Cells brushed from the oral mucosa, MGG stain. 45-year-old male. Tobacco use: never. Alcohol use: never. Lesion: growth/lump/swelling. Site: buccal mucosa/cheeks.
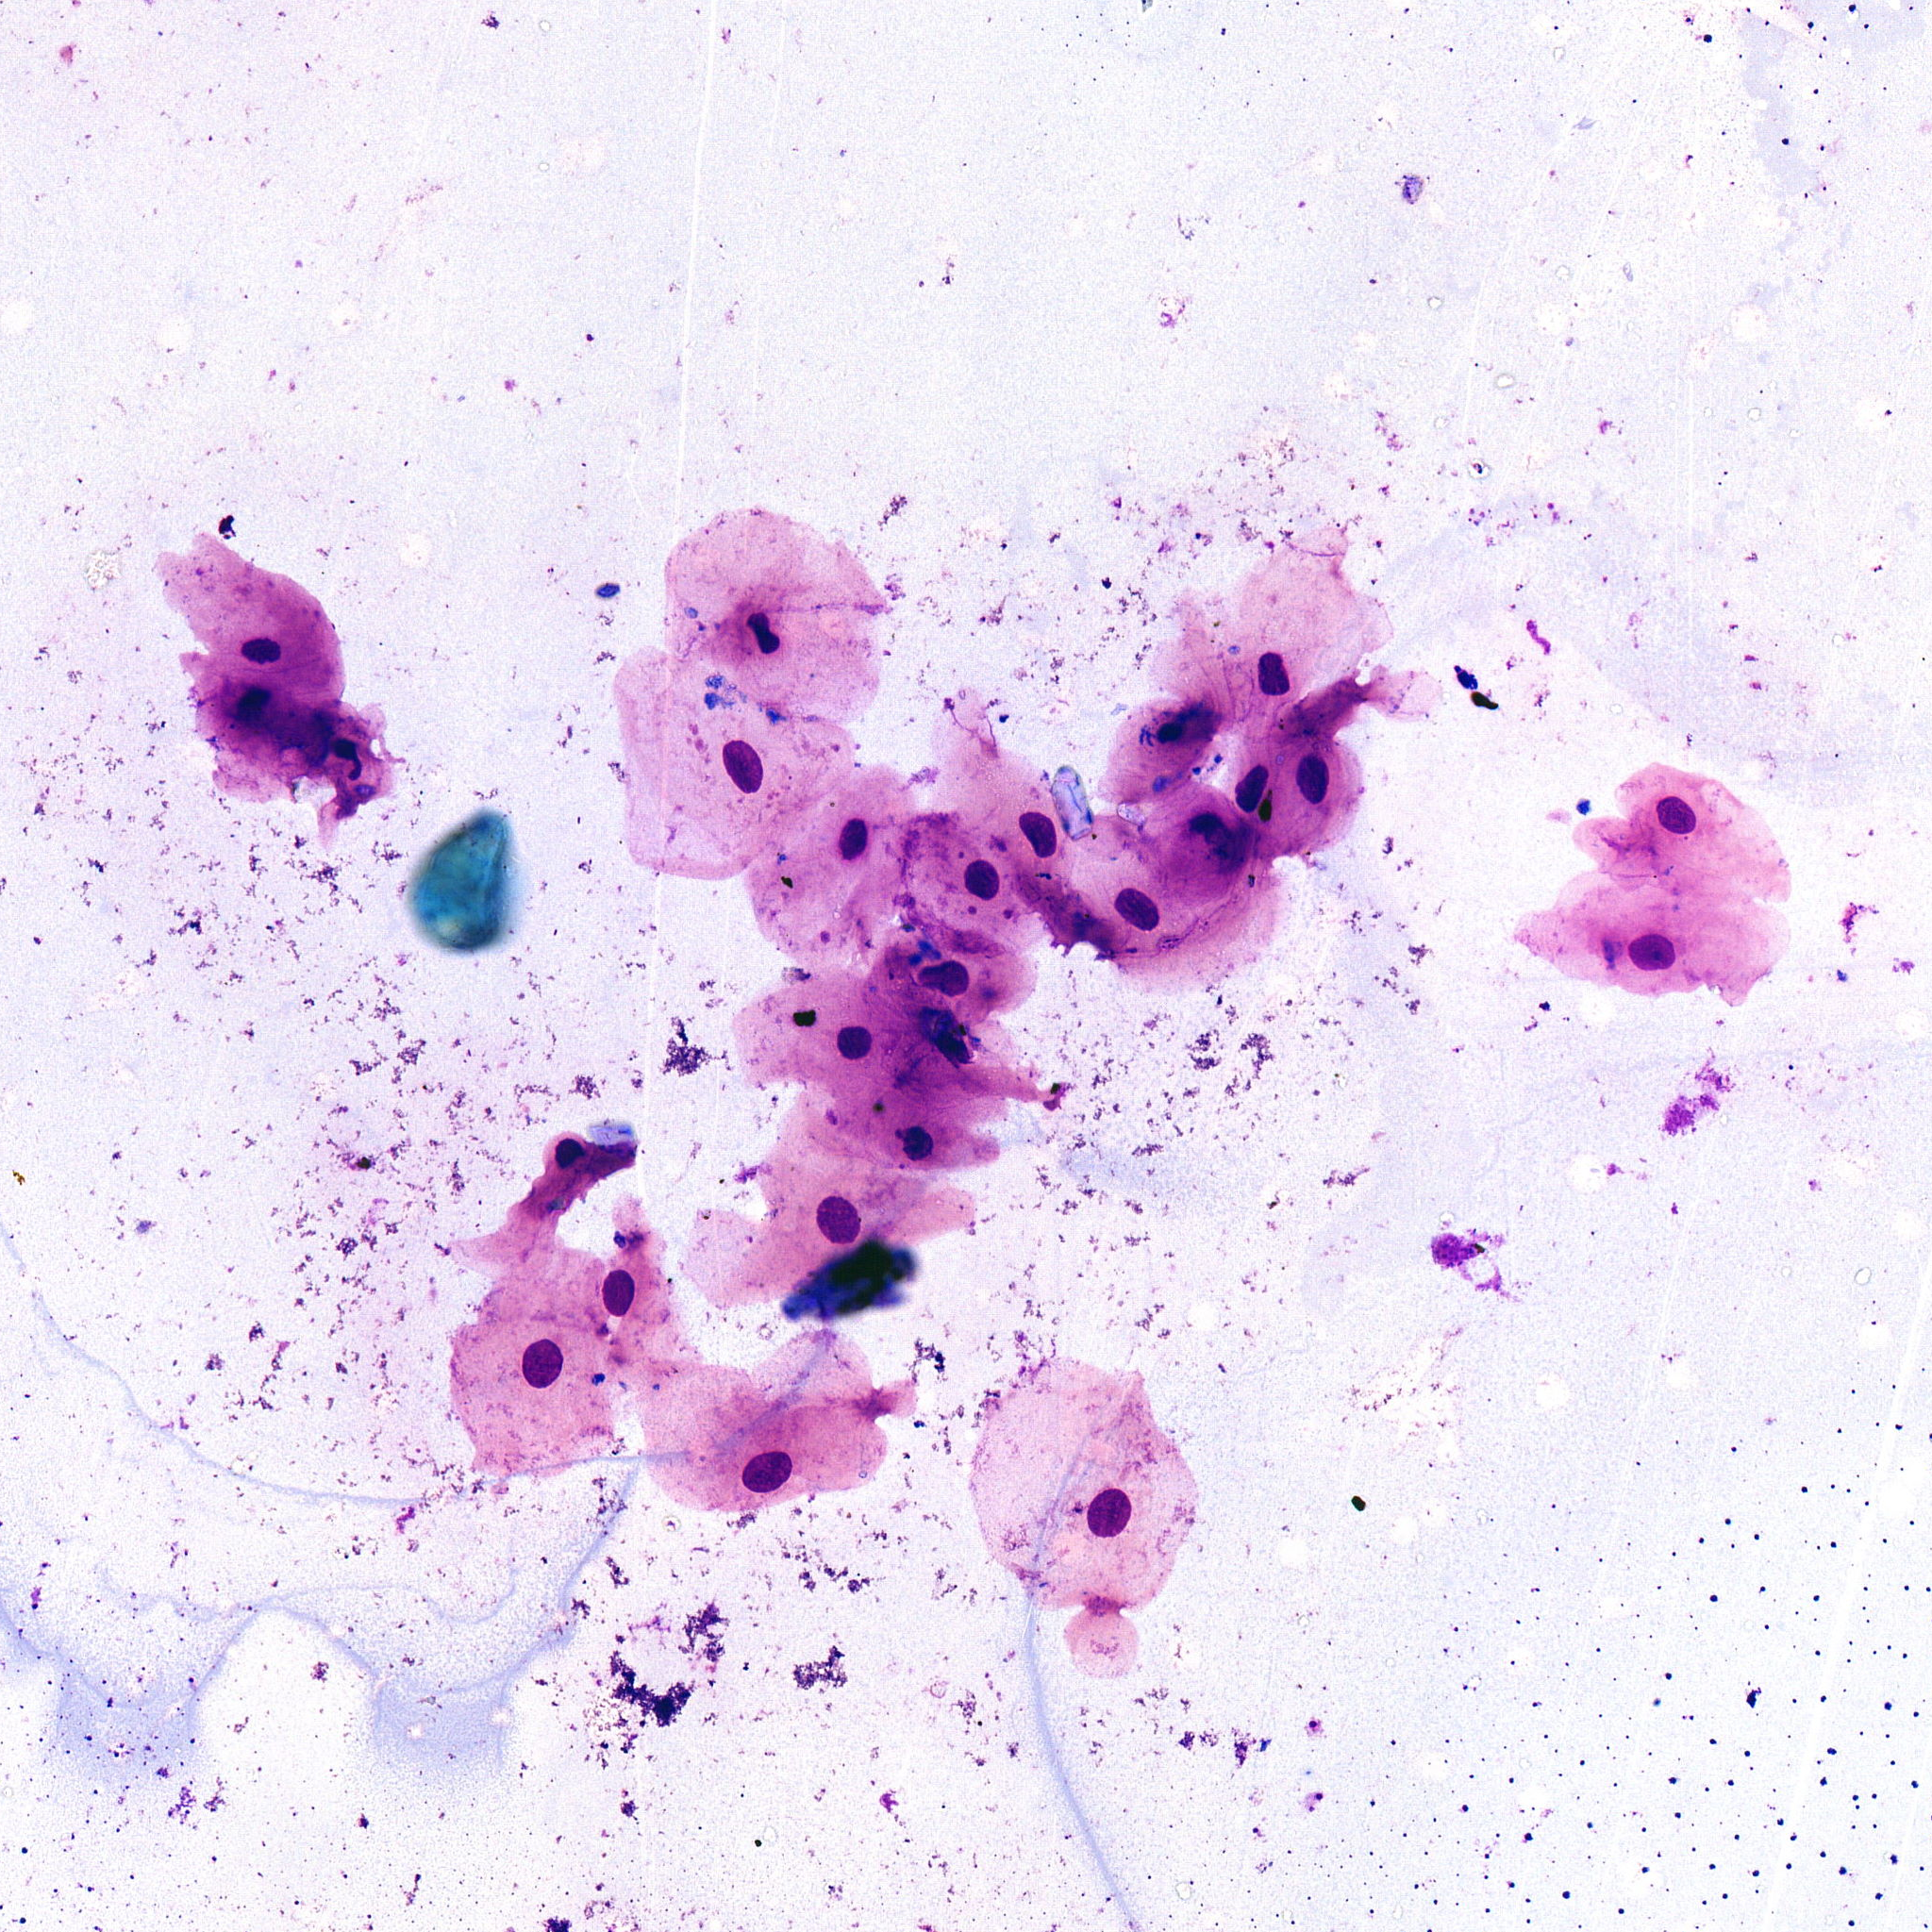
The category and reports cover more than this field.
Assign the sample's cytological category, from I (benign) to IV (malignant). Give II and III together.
Category I: normal or benign squamous epithelial cells, no cytological atypia.
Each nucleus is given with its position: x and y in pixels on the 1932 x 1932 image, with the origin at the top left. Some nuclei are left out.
Nuclei: x=261, y=651; x=1274, y=674; x=254, y=707; x=742, y=767; x=1313, y=779; x=1251, y=791; x=1678, y=815; x=1038, y=835; x=853, y=840; x=982, y=879; x=1137, y=909; x=1652, y=953; x=949, y=979; x=855, y=1043; x=917, y=1143; x=839, y=1221; x=618, y=1293; x=542, y=1365; x=768, y=1472; x=1110, y=1513
Original report on the patient: Normal.
Later read of this slide: Normal.